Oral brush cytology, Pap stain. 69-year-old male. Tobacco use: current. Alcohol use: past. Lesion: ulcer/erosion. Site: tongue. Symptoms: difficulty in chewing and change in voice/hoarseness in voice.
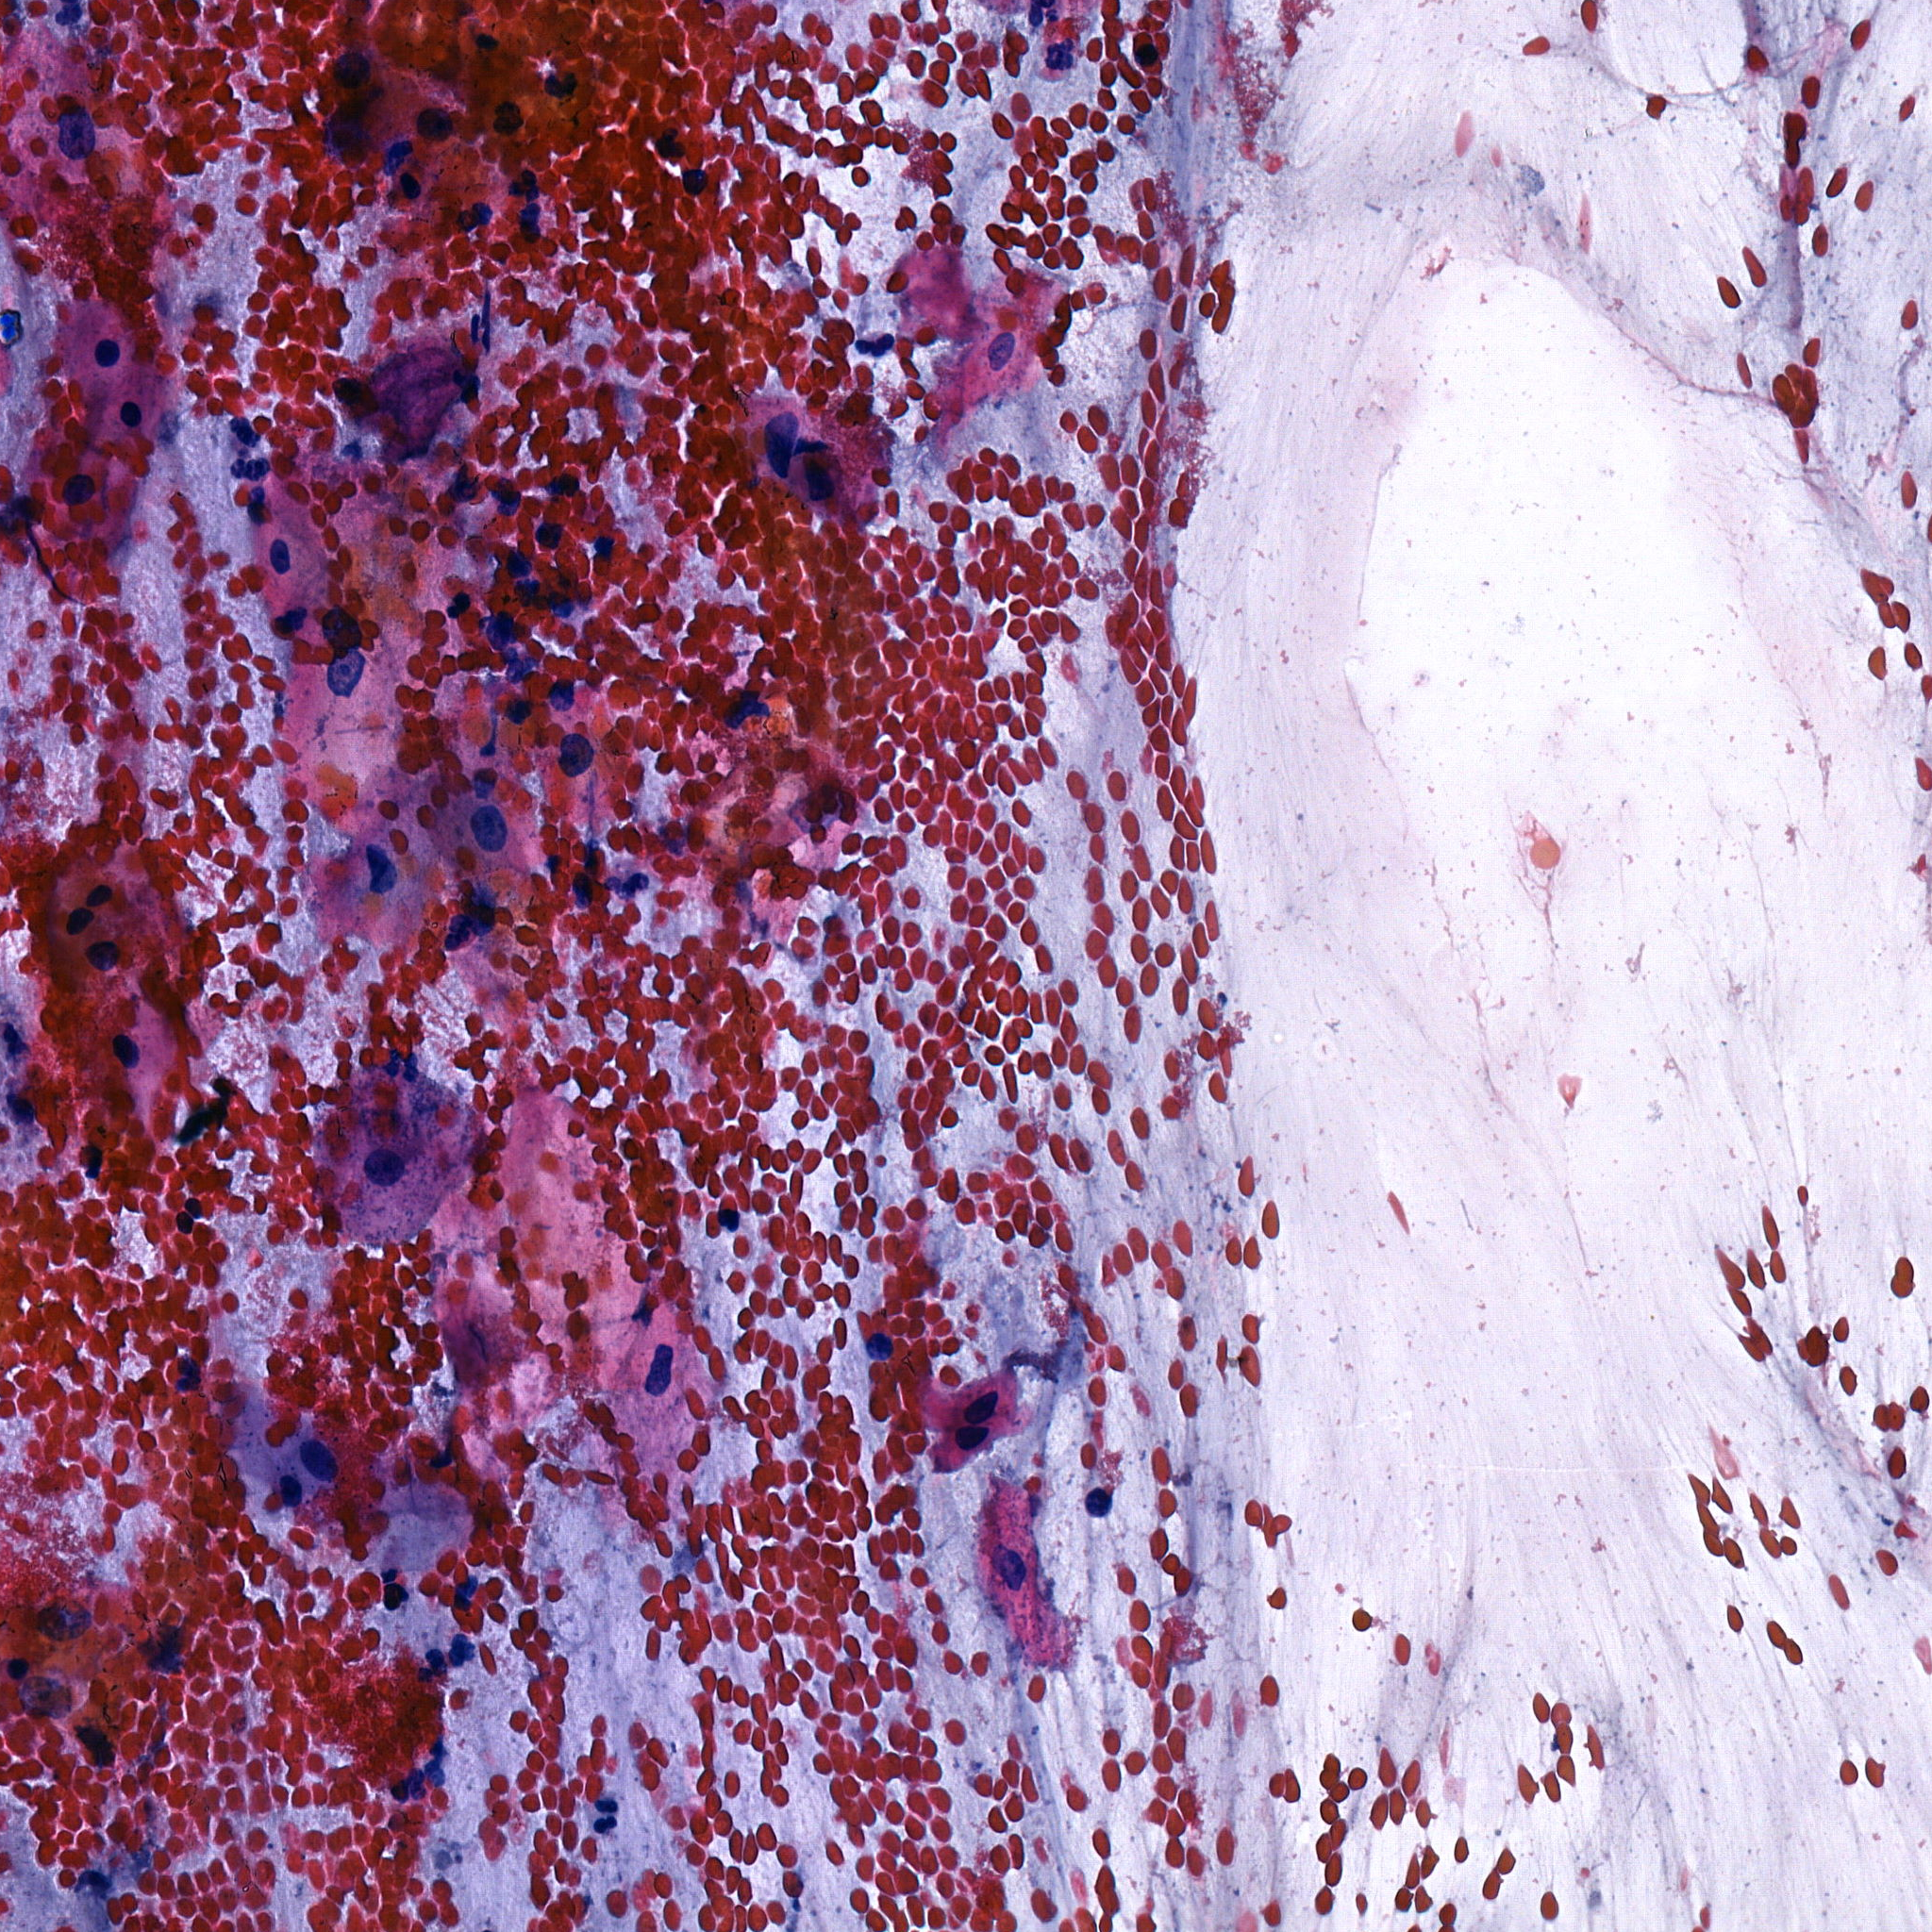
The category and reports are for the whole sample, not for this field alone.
The sample was graded category II or III on a scale from I to IV: changes from mild to suspicious, short of a definite malignant diagnosis.
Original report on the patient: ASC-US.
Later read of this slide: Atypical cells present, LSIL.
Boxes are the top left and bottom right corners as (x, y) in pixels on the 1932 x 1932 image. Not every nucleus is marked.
Nuclei: (58, 110), (94, 159); (989, 333), (1012, 370); (96, 341), (119, 365); (120, 403), (142, 427); (768, 414), (797, 475); (270, 540), (290, 575); (324, 606), (358, 655); (327, 647), (364, 696); (559, 735), (593, 775); (470, 805), (507, 851); (366, 845), (396, 893); (87, 887), (111, 906); (67, 909), (92, 932); (86, 941), (119, 970); (112, 1034), (139, 1067); (363, 1148), (404, 1186); (966, 1392), (997, 1422); (957, 1428), (989, 1449); (300, 1441), (336, 1479)